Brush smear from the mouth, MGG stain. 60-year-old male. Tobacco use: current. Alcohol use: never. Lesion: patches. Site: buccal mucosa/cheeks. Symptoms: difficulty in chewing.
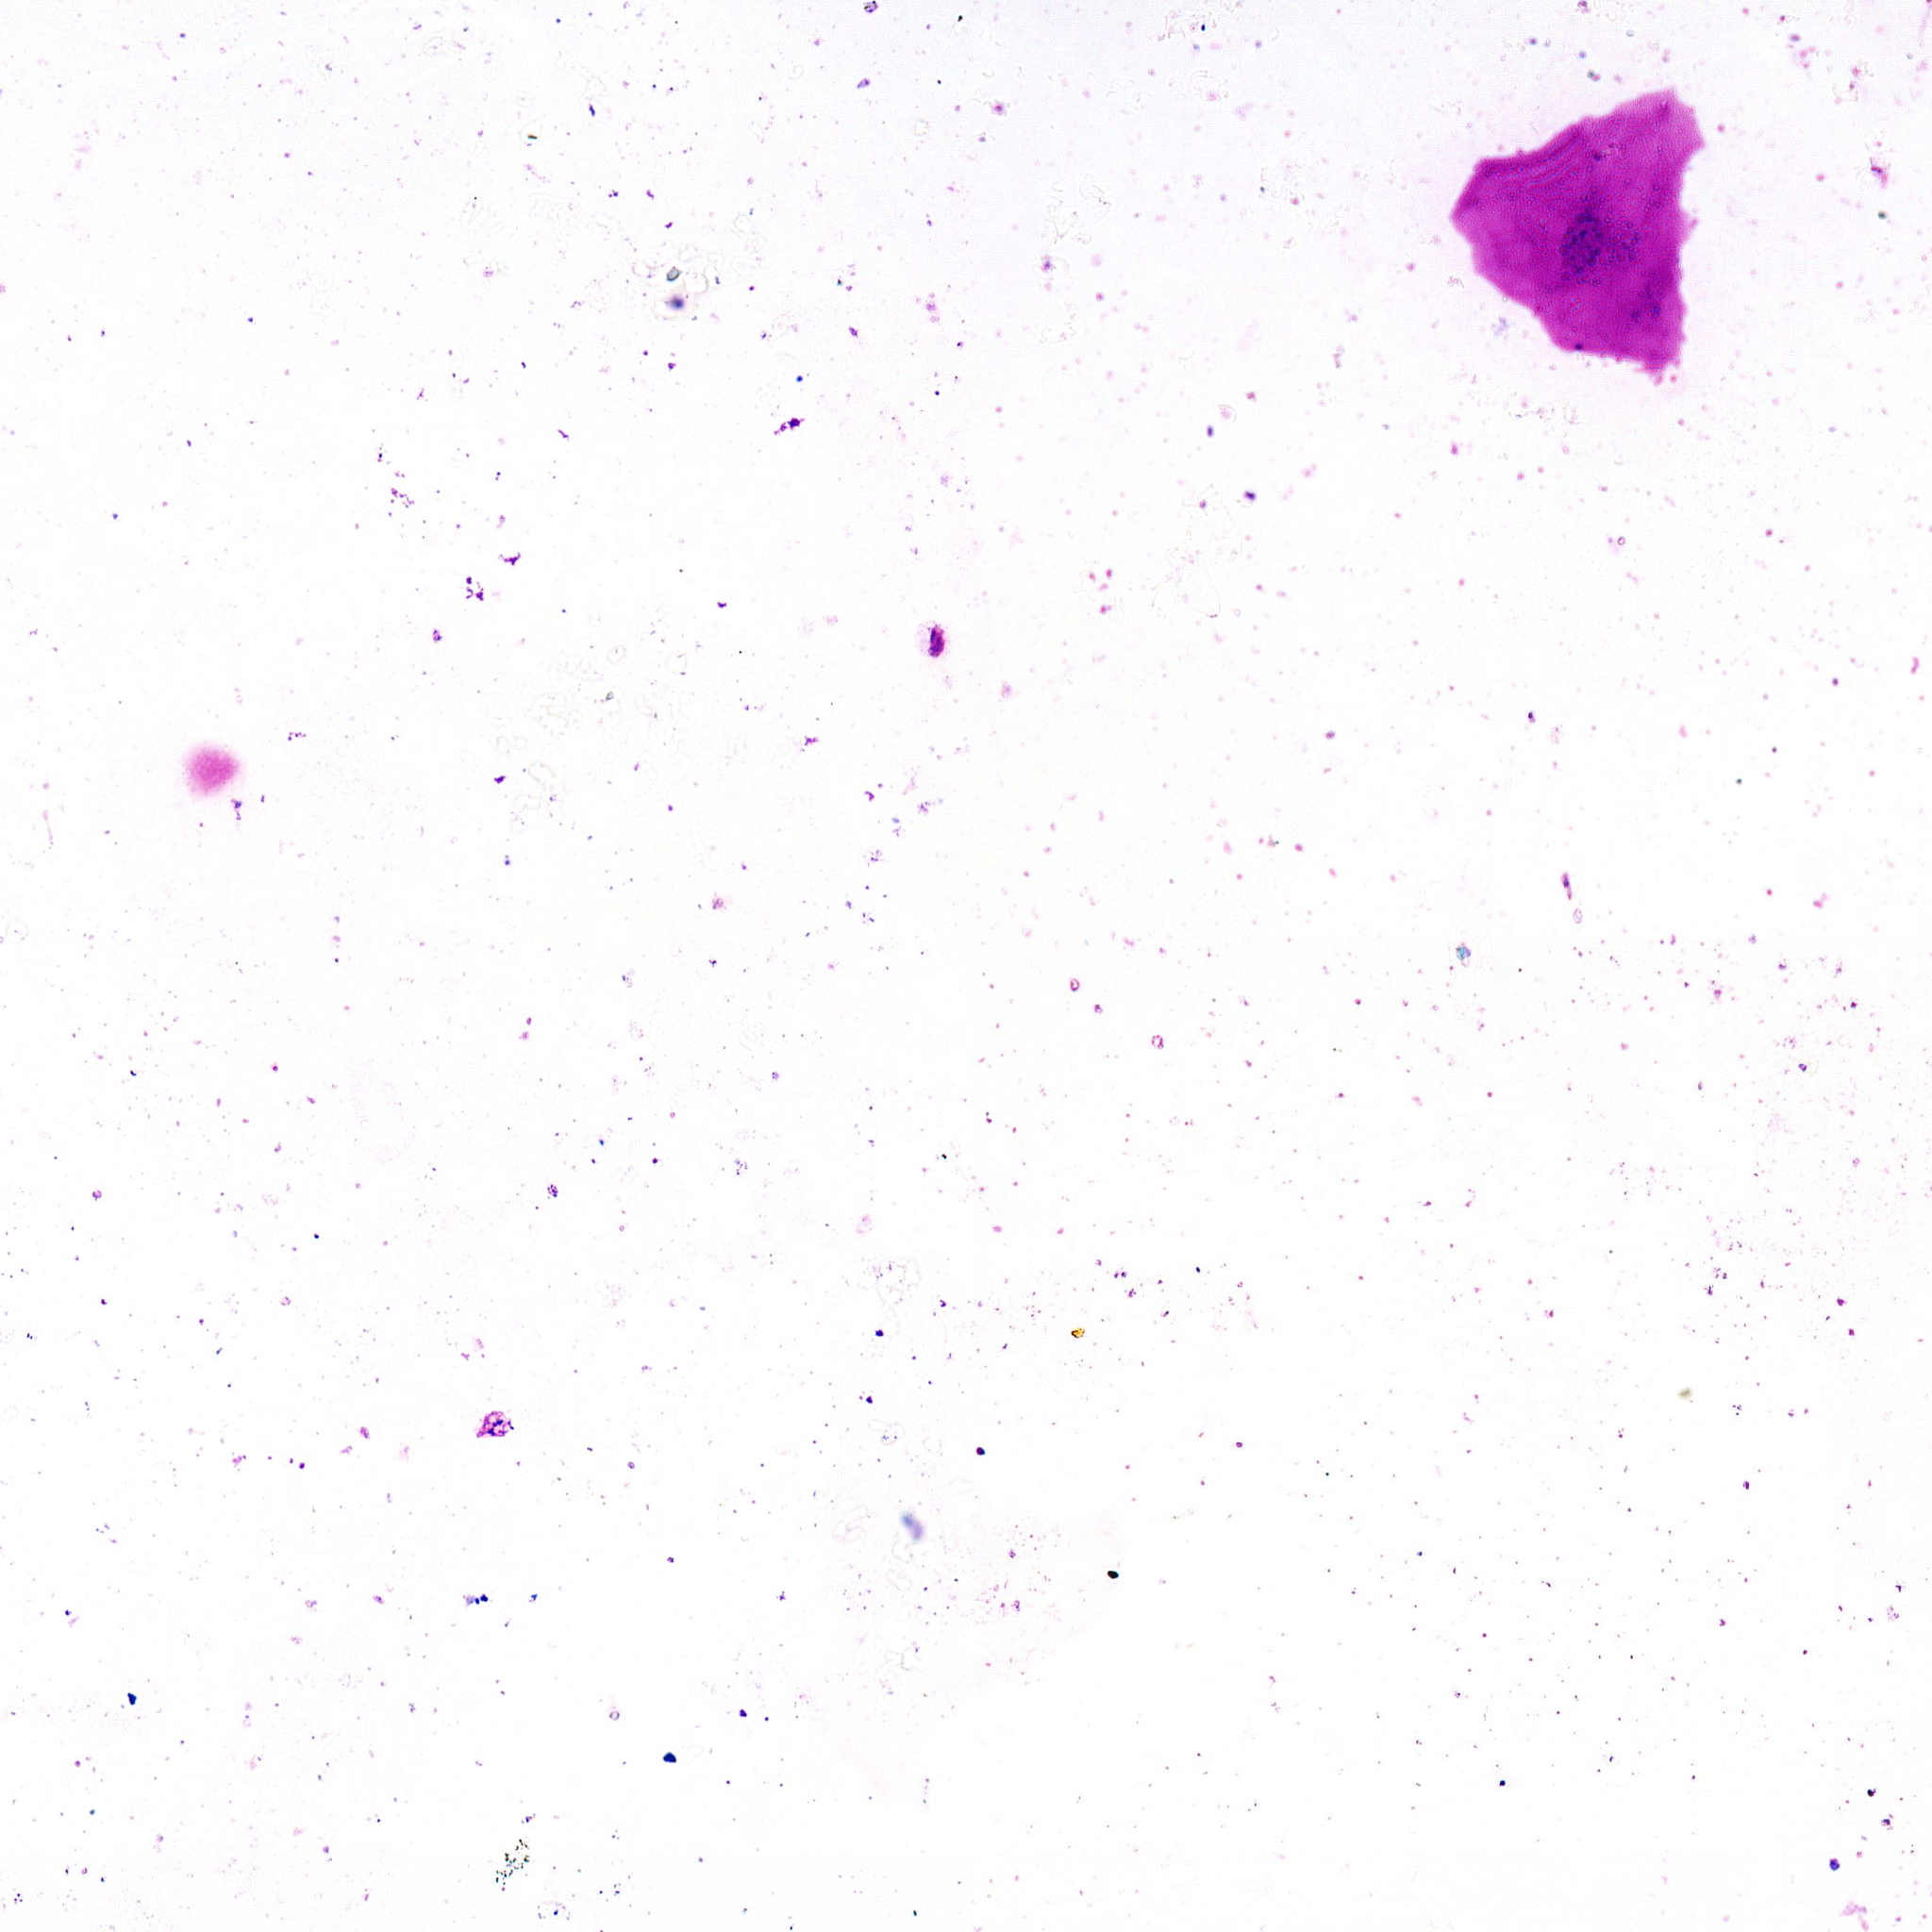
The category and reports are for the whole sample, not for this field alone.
Sample category I (scale I to IV): benign squamous cells without atypia.
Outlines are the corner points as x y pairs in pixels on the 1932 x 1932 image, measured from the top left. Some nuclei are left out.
- [1563 253 1563 274 1567 279 1582 277 1597 265 1604 247 1604 231 1591 210 1581 210 1571 222 1567 229]: cell nucleus
Original report on the patient: Normal.
Later read of this slide: NILM.